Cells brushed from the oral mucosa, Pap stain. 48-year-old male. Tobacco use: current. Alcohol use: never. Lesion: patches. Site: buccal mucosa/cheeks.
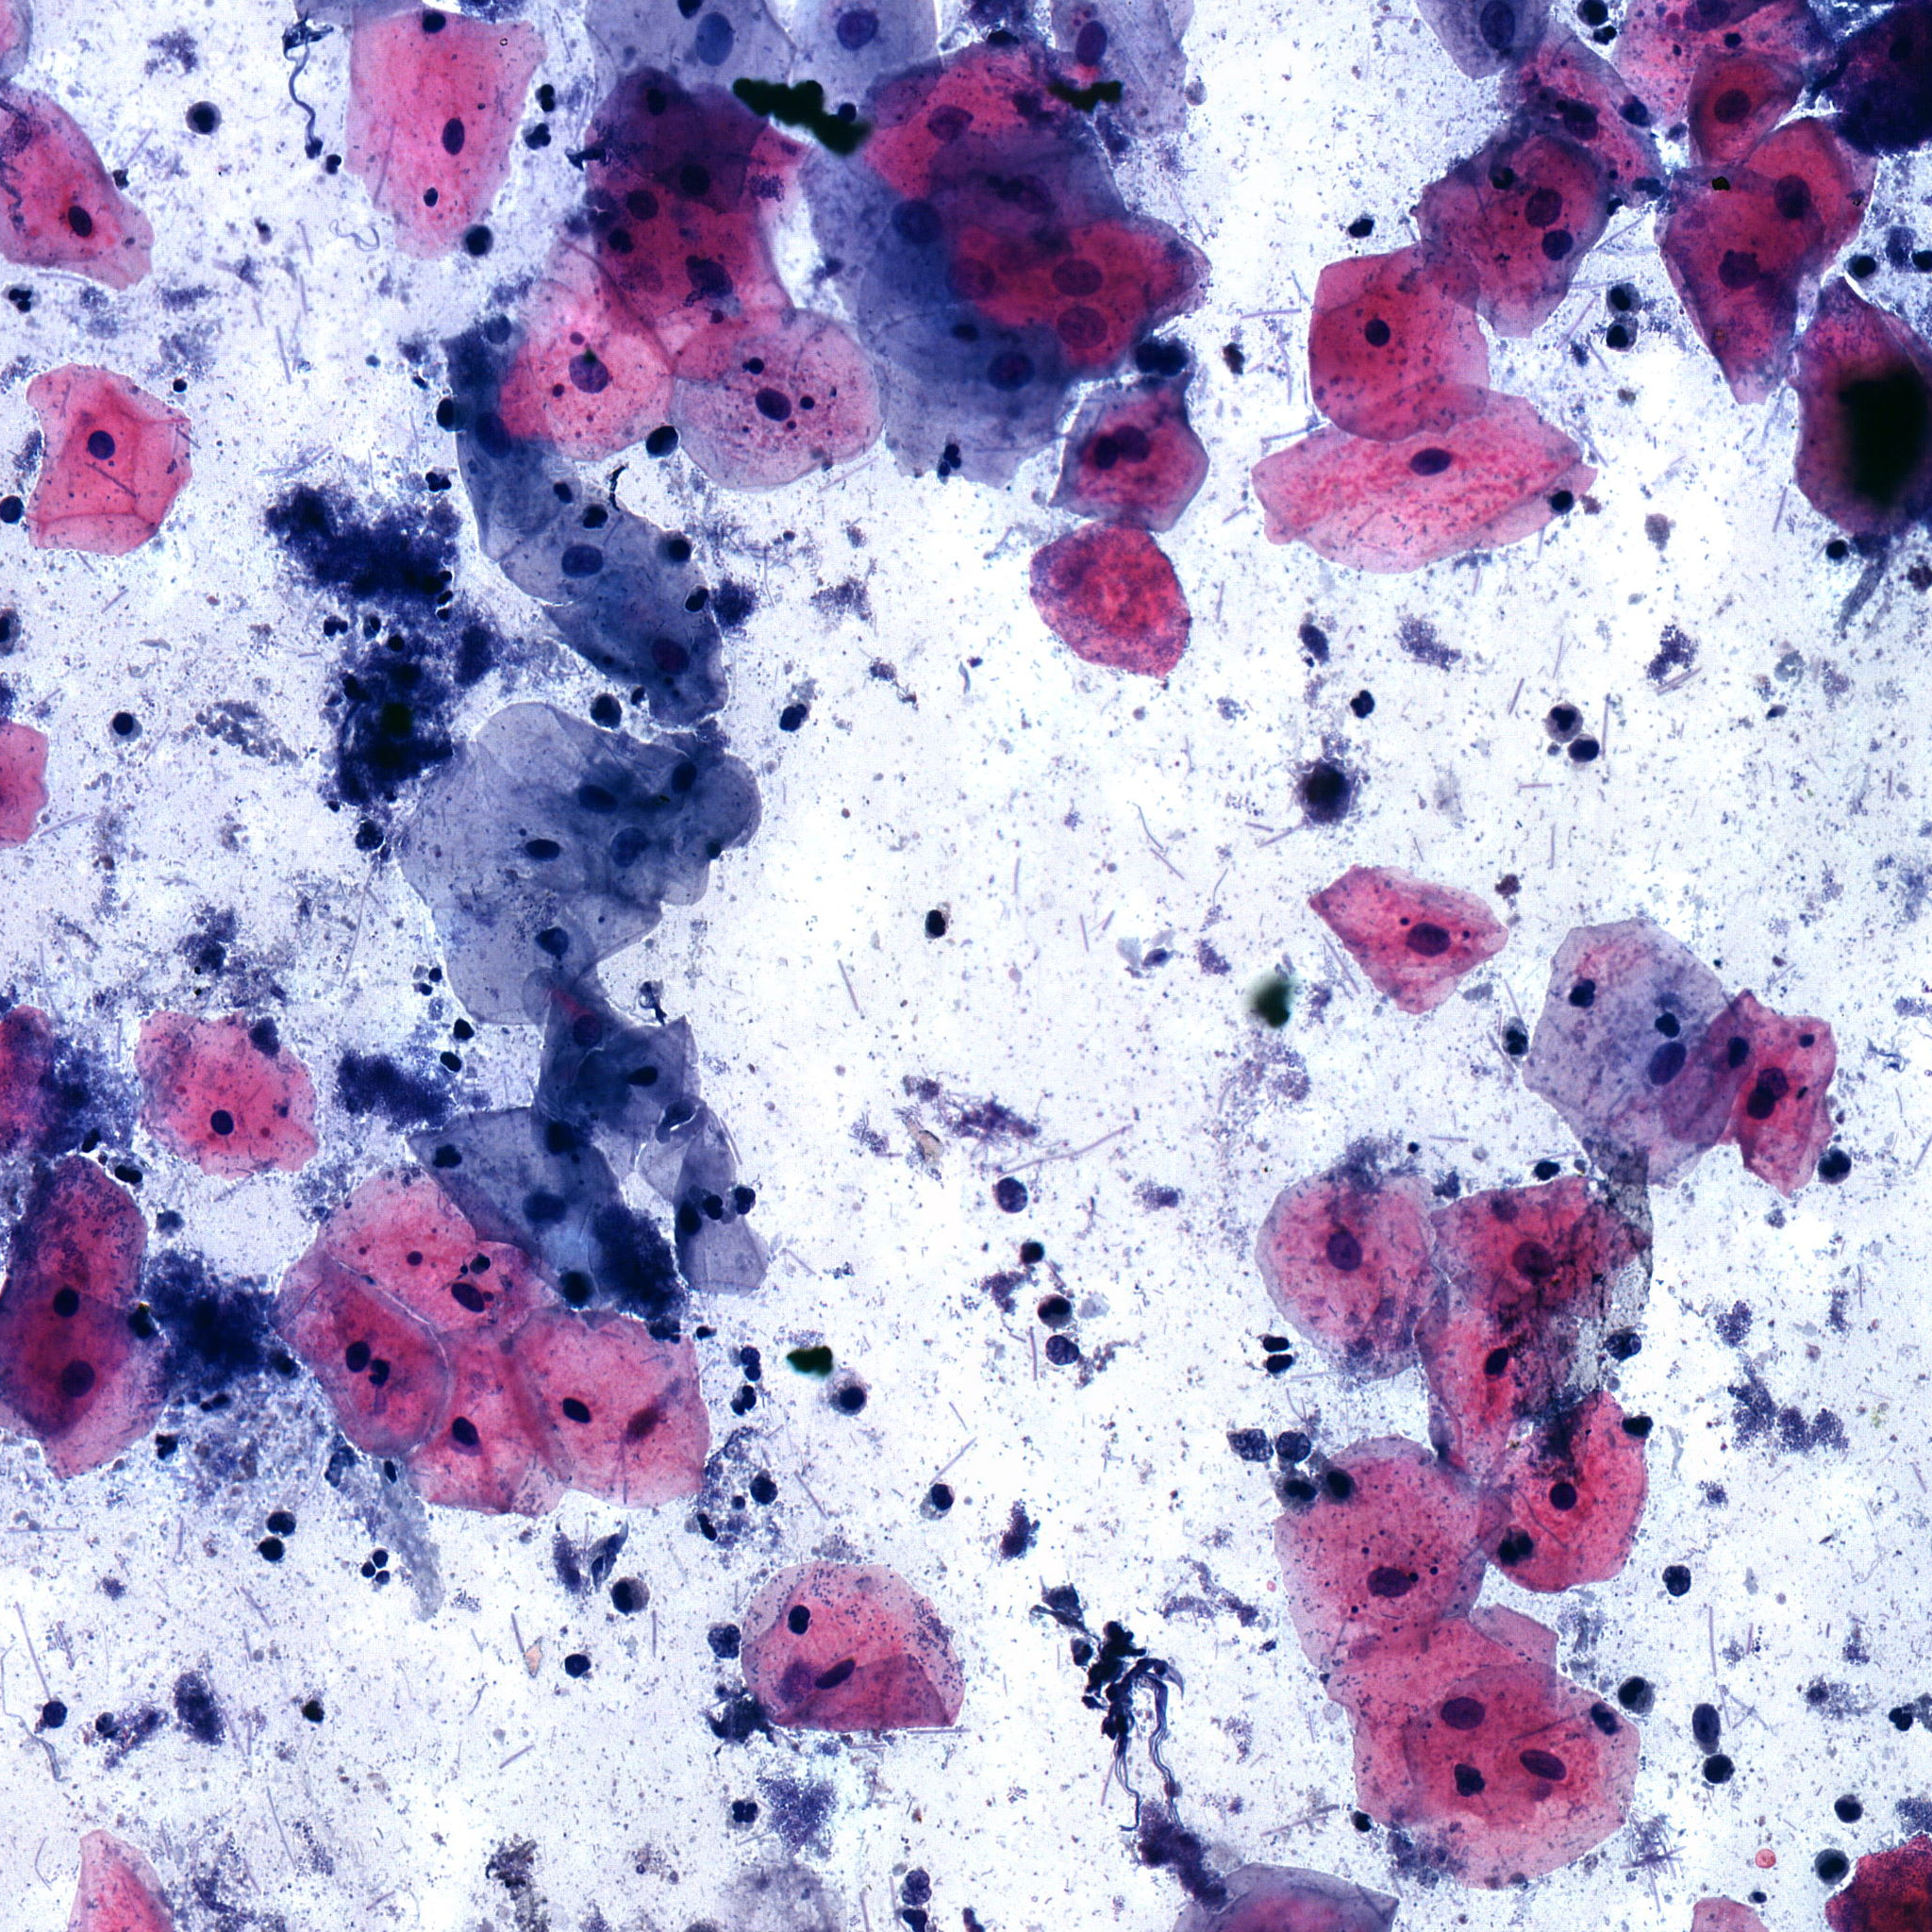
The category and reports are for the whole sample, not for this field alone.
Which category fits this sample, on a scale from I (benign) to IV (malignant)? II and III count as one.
Category I: normal or benign squamous epithelial cells, no cytological atypia.
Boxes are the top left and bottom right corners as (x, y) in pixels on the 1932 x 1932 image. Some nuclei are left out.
Nuclei: (1684, 0), (1731, 33); (1481, 0), (1515, 48); (837, 12), (877, 50); (695, 12), (734, 66); (1076, 21), (1106, 66); (1716, 90), (1751, 125); (926, 105), (973, 142); (1564, 107), (1599, 142); (442, 118), (466, 156); (682, 166), (708, 195); (1013, 175), (1053, 213); (1773, 175), (1811, 219); (628, 192), (657, 218); (1524, 188), (1563, 228); (69, 206), (92, 237); (891, 201), (941, 244); (1541, 229), (1573, 263); (1718, 251), (1760, 290); (686, 257), (733, 299); (1055, 261), (1103, 295); (947, 261), (993, 297); (1059, 308), (1108, 348); (1363, 319), (1389, 347); (988, 353), (1033, 391); (567, 356), (608, 395); (758, 388), (791, 422); (473, 412), (512, 458); (1116, 425), (1150, 461); (88, 431), (115, 459); (1411, 449), (1452, 475); (560, 546), (605, 577); (653, 639), (691, 674); (673, 763), (694, 790); (580, 786), (616, 813); (611, 828), (648, 868); (526, 841), (558, 860); (1407, 924), (1449, 956); (535, 927), (569, 955); (572, 1015), (604, 1047); (1650, 1041), (1686, 1085); (628, 1067), (658, 1086); (1757, 1067), (1788, 1099); (209, 1109), (234, 1136); (547, 1123), (577, 1155); (525, 1194), (566, 1224); (1324, 1230), (1363, 1274); (1514, 1241), (1554, 1282); (563, 1274), (587, 1305); (451, 1282), (485, 1311); (54, 1289), (79, 1316); (345, 1341), (370, 1373); (1485, 1348), (1508, 1375); (62, 1361), (96, 1396); (562, 1398), (591, 1424); (450, 1417), (479, 1445); (1551, 1483), (1576, 1509); (1366, 1568), (1409, 1596); (789, 1605), (810, 1635); (1440, 1696), (1485, 1730); (1519, 1750), (1566, 1781); (1455, 1764), (1483, 1797)
First report, for the patient: Normal.
Second report, for this slide: NILM.